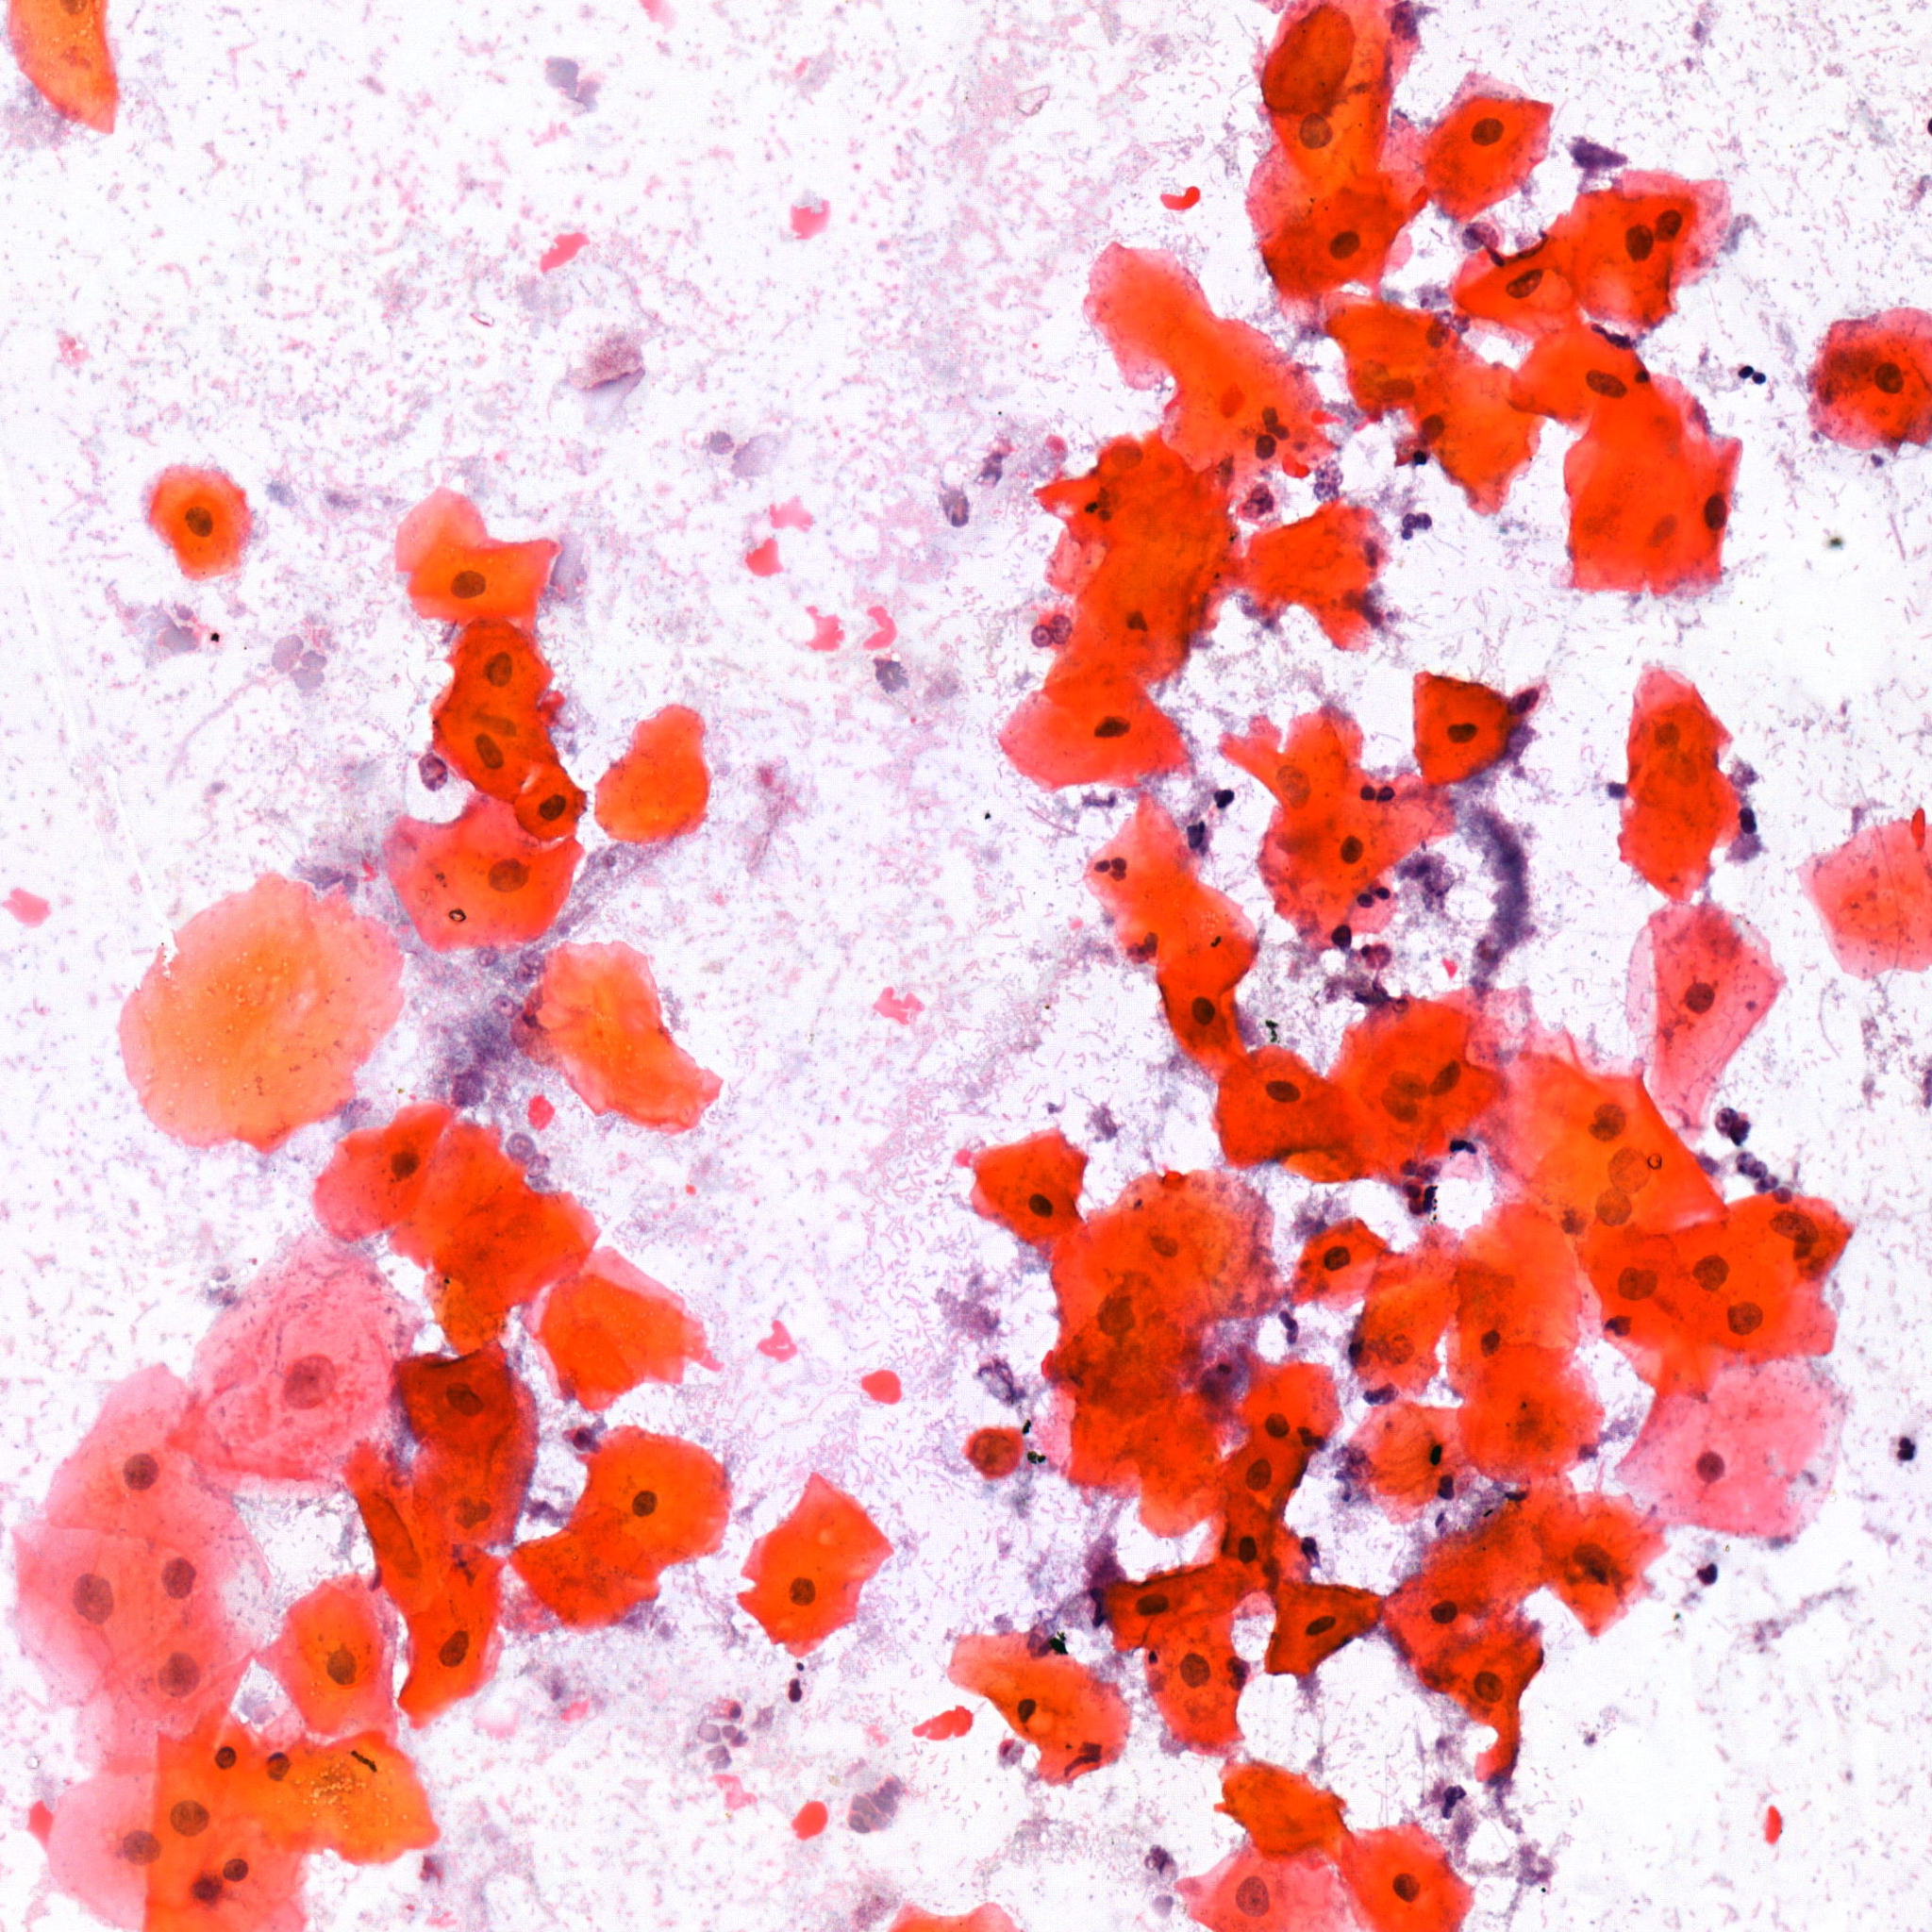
Cells brushed from the oral mucosa, Papanicolaou stain.
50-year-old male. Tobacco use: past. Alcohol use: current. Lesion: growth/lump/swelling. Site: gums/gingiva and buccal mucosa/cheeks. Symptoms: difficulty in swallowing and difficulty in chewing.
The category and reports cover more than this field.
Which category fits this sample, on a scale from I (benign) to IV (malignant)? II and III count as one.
Category I: benign squamous cells without atypia.
First report, for the patient: Focal dense lymphocytic infiltrate with fibrosis.
Second report, for this slide: Normal, cluster.
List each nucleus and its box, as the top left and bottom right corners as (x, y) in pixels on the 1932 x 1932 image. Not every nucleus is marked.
Nuclei: (1298, 113), (1331, 150); (1470, 118), (1504, 147); (1654, 210), (1681, 240); (1624, 224), (1654, 262); (1328, 230), (1360, 259); (1505, 270), (1543, 299); (1426, 321), (1448, 347); (1875, 363), (1905, 393); (1585, 368), (1626, 400); (1380, 378), (1414, 397); (1216, 385), (1245, 419); (1417, 413), (1445, 446); (1255, 436), (1275, 459); (1109, 444), (1142, 470); (1705, 497), (1728, 529); (186, 508), (212, 537); (1646, 513), (1678, 548); (451, 571), (486, 598); (486, 652), (512, 687); (475, 712), (518, 735); (1092, 716), (1129, 739); (1446, 723), (1478, 744); (1654, 722), (1679, 748); (475, 734), (504, 768); (1664, 755), (1698, 784); (1277, 765), (1310, 808); (539, 795), (565, 820); (1341, 835), (1364, 863); (489, 858), (529, 891); (1686, 982), (1715, 1014); (1191, 997), (1215, 1025); (1390, 1072), (1426, 1098); (1267, 1080), (1299, 1103); (1381, 1088), (1415, 1121); (1590, 1105), (1625, 1141); (391, 1153), (419, 1180); (1609, 1150), (1649, 1191); (1028, 1193), (1052, 1217); (1597, 1191), (1631, 1225); (1771, 1212), (1820, 1241); (1151, 1237), (1179, 1257); (1324, 1246), (1351, 1269); (1693, 1255), (1730, 1291); (1616, 1267), (1657, 1301); (1097, 1294), (1135, 1335); (1725, 1301), (1763, 1336); (1605, 1315), (1631, 1339); (1481, 1329), (1501, 1357); (283, 1352), (336, 1409); (1364, 1380), (1399, 1407); (447, 1382), (482, 1415); (1266, 1412), (1288, 1437); (1298, 1427), (1327, 1452); (1430, 1444), (1441, 1465); (1695, 1452), (1725, 1484); (123, 1452), (158, 1490); (1247, 1459), (1272, 1491); (1437, 1474), (1456, 1500); (631, 1491), (658, 1517); (1239, 1537), (1256, 1563); (1573, 1541), (1610, 1588); (162, 1557), (197, 1600); (788, 1577), (815, 1606); (74, 1574), (114, 1624); (1136, 1593), (1170, 1616); (1429, 1600), (1457, 1624); (1306, 1615), (1337, 1635); (437, 1630), (471, 1669); (326, 1649), (357, 1684); (1182, 1652), (1211, 1690); (1227, 1655), (1250, 1693); (158, 1652), (200, 1698); (1473, 1670), (1503, 1703); (1018, 1698), (1036, 1724); (214, 1747), (235, 1768); (1063, 1741), (1102, 1778); (267, 1753), (290, 1781); (169, 1801), (210, 1836); (125, 1831), (162, 1866); (224, 1858), (248, 1880); (1393, 1874), (1420, 1902); (192, 1874), (223, 1906); (1235, 1875), (1271, 1918)